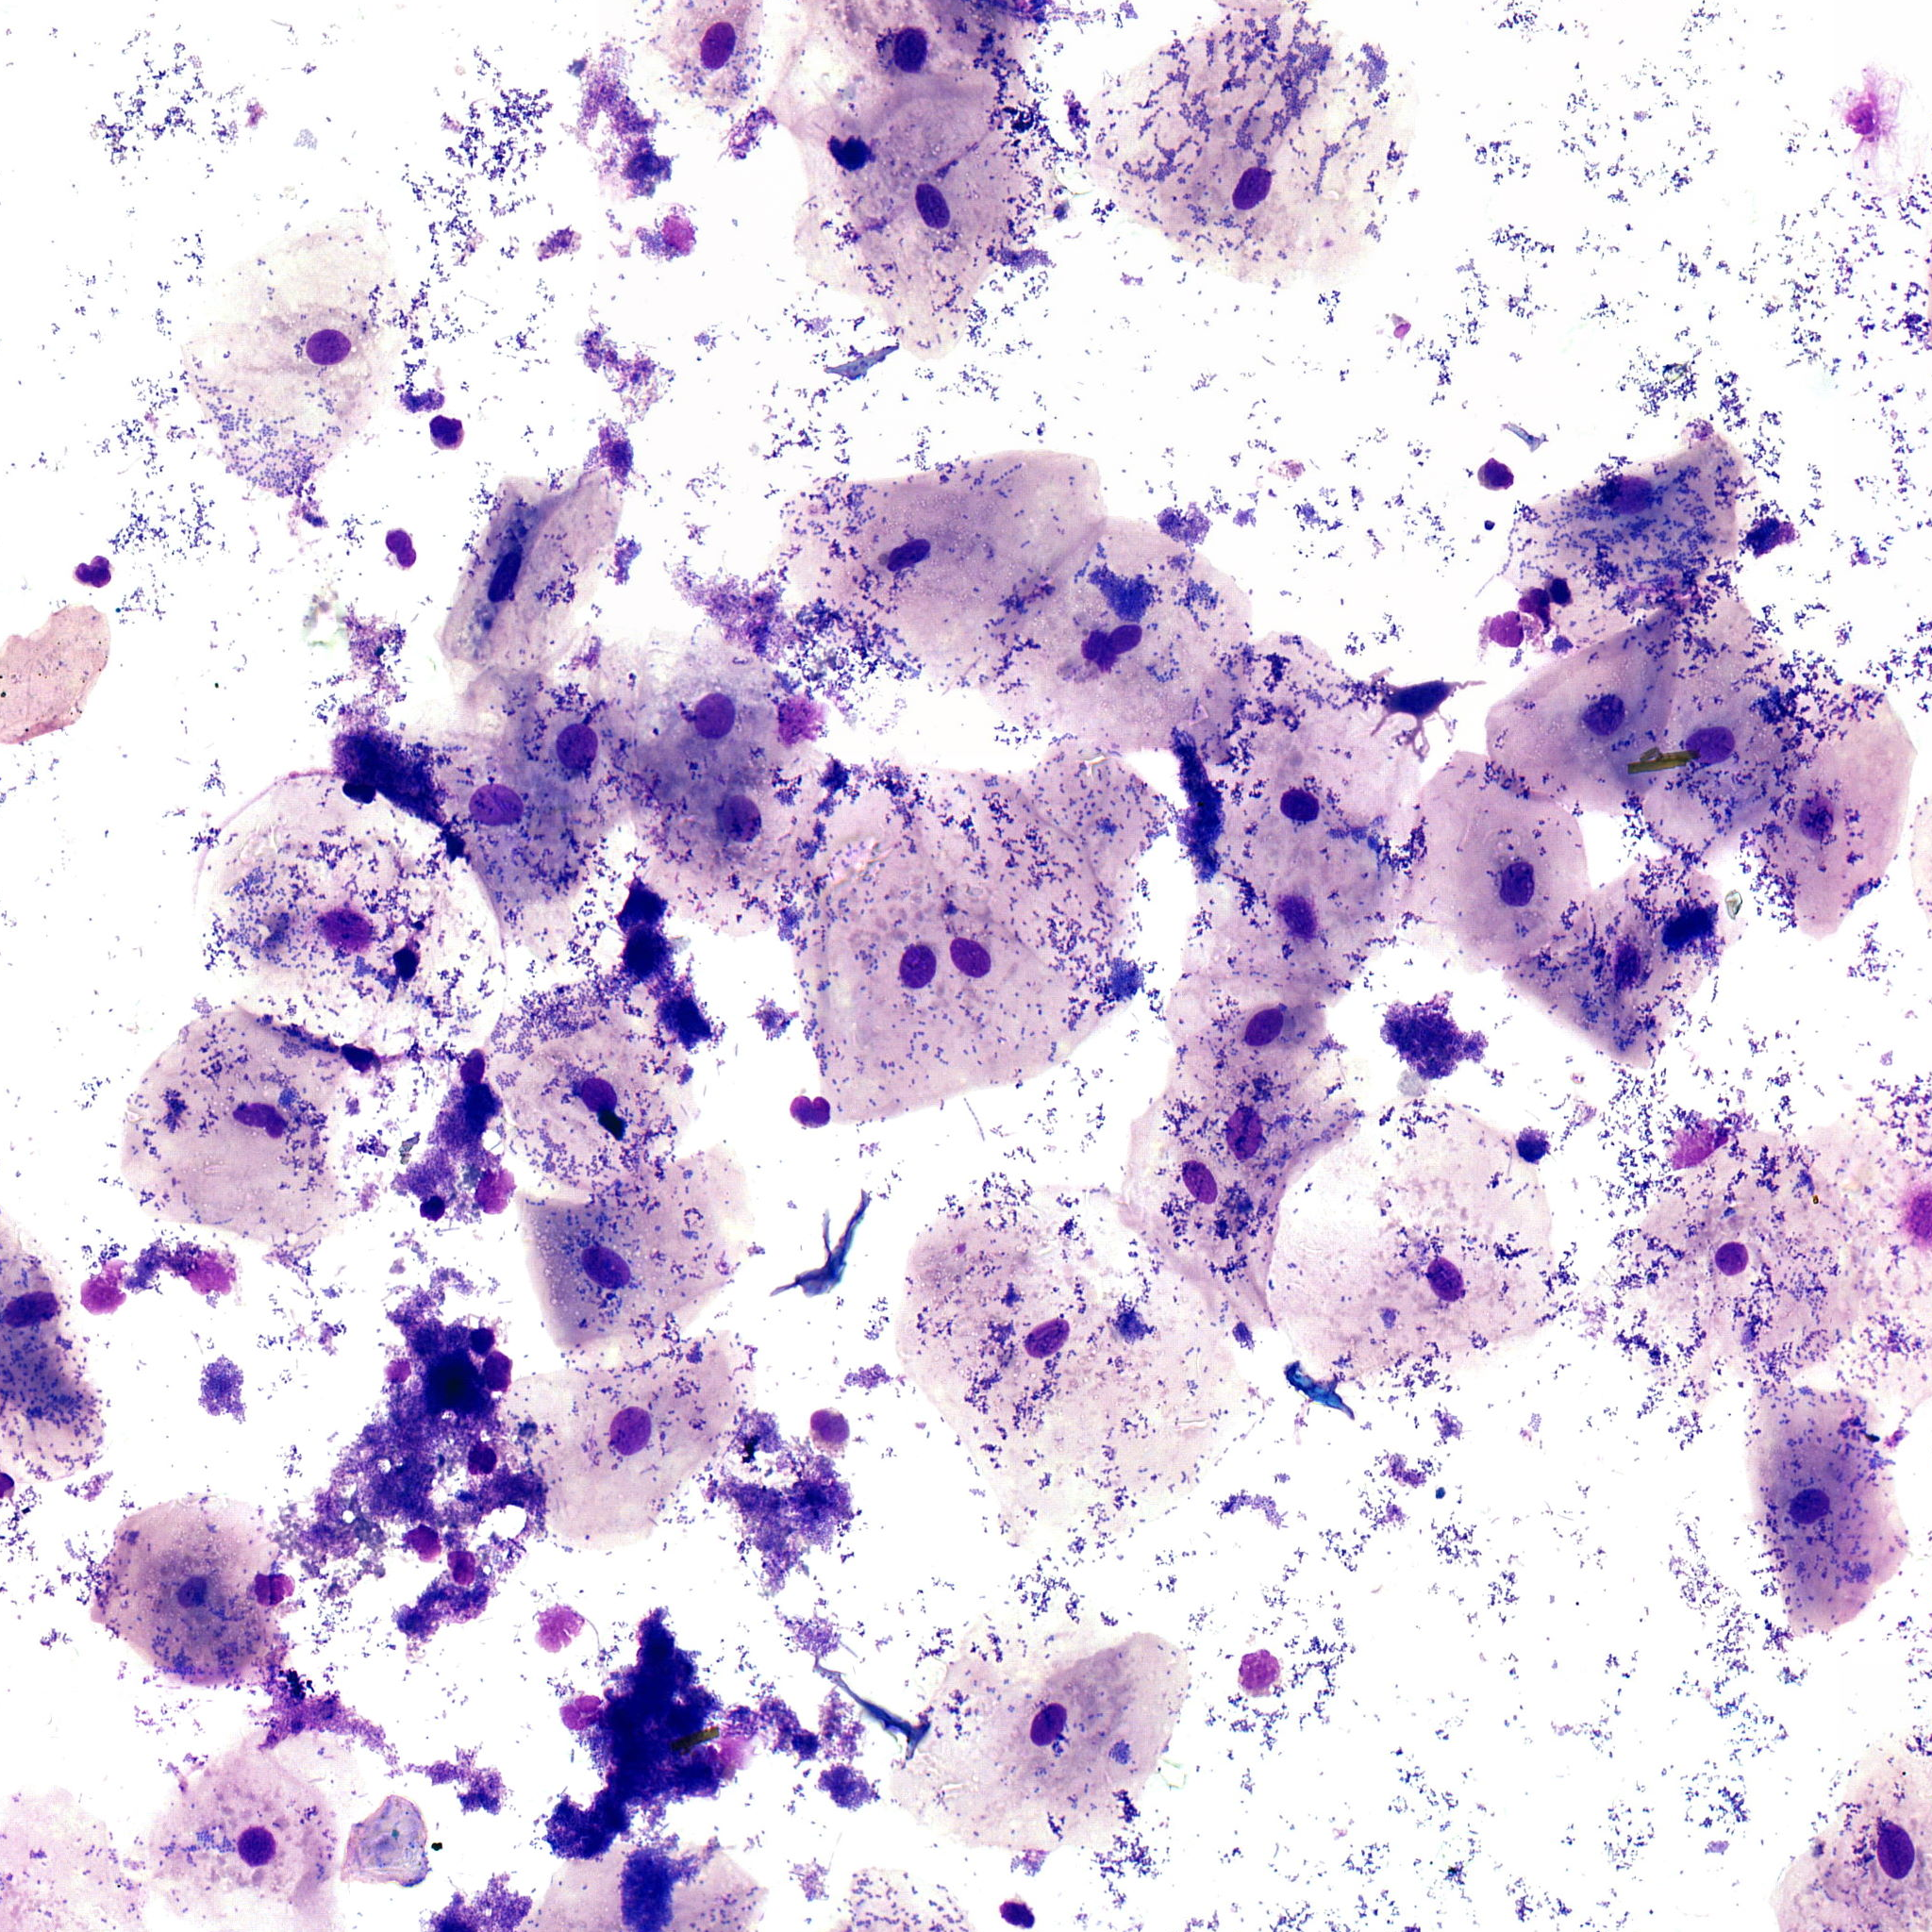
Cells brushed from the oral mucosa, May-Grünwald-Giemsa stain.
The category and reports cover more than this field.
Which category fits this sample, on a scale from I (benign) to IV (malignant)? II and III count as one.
Category I: benign squamous cells without atypia.
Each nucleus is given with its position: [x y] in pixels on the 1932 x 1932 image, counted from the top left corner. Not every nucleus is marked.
Nuclei: [717 45]; [910 49]; [1252 188]; [932 205]; [329 348]; [1631 495]; [909 555]; [504 578]; [1125 639]; [1602 714]; [710 716]; [1709 745]; [576 748]; [497 804]; [1299 806]; [738 818]; [1816 818]; [1516 882]; [1298 916]; [349 930]; [970 958]; [917 966]; [1264 1026]; [260 1120]; [1244 1133]; [1200 1183]; [1731 1259]; [606 1266]; [1445 1279]; [32 1310]; [1048 1339]; [630 1432]; [1809 1507]; [192 1593]; [1048 1724]; [256 1846]; [1895 1849]
First report, for the patient: Normal.
Second report, for this slide: NILM.